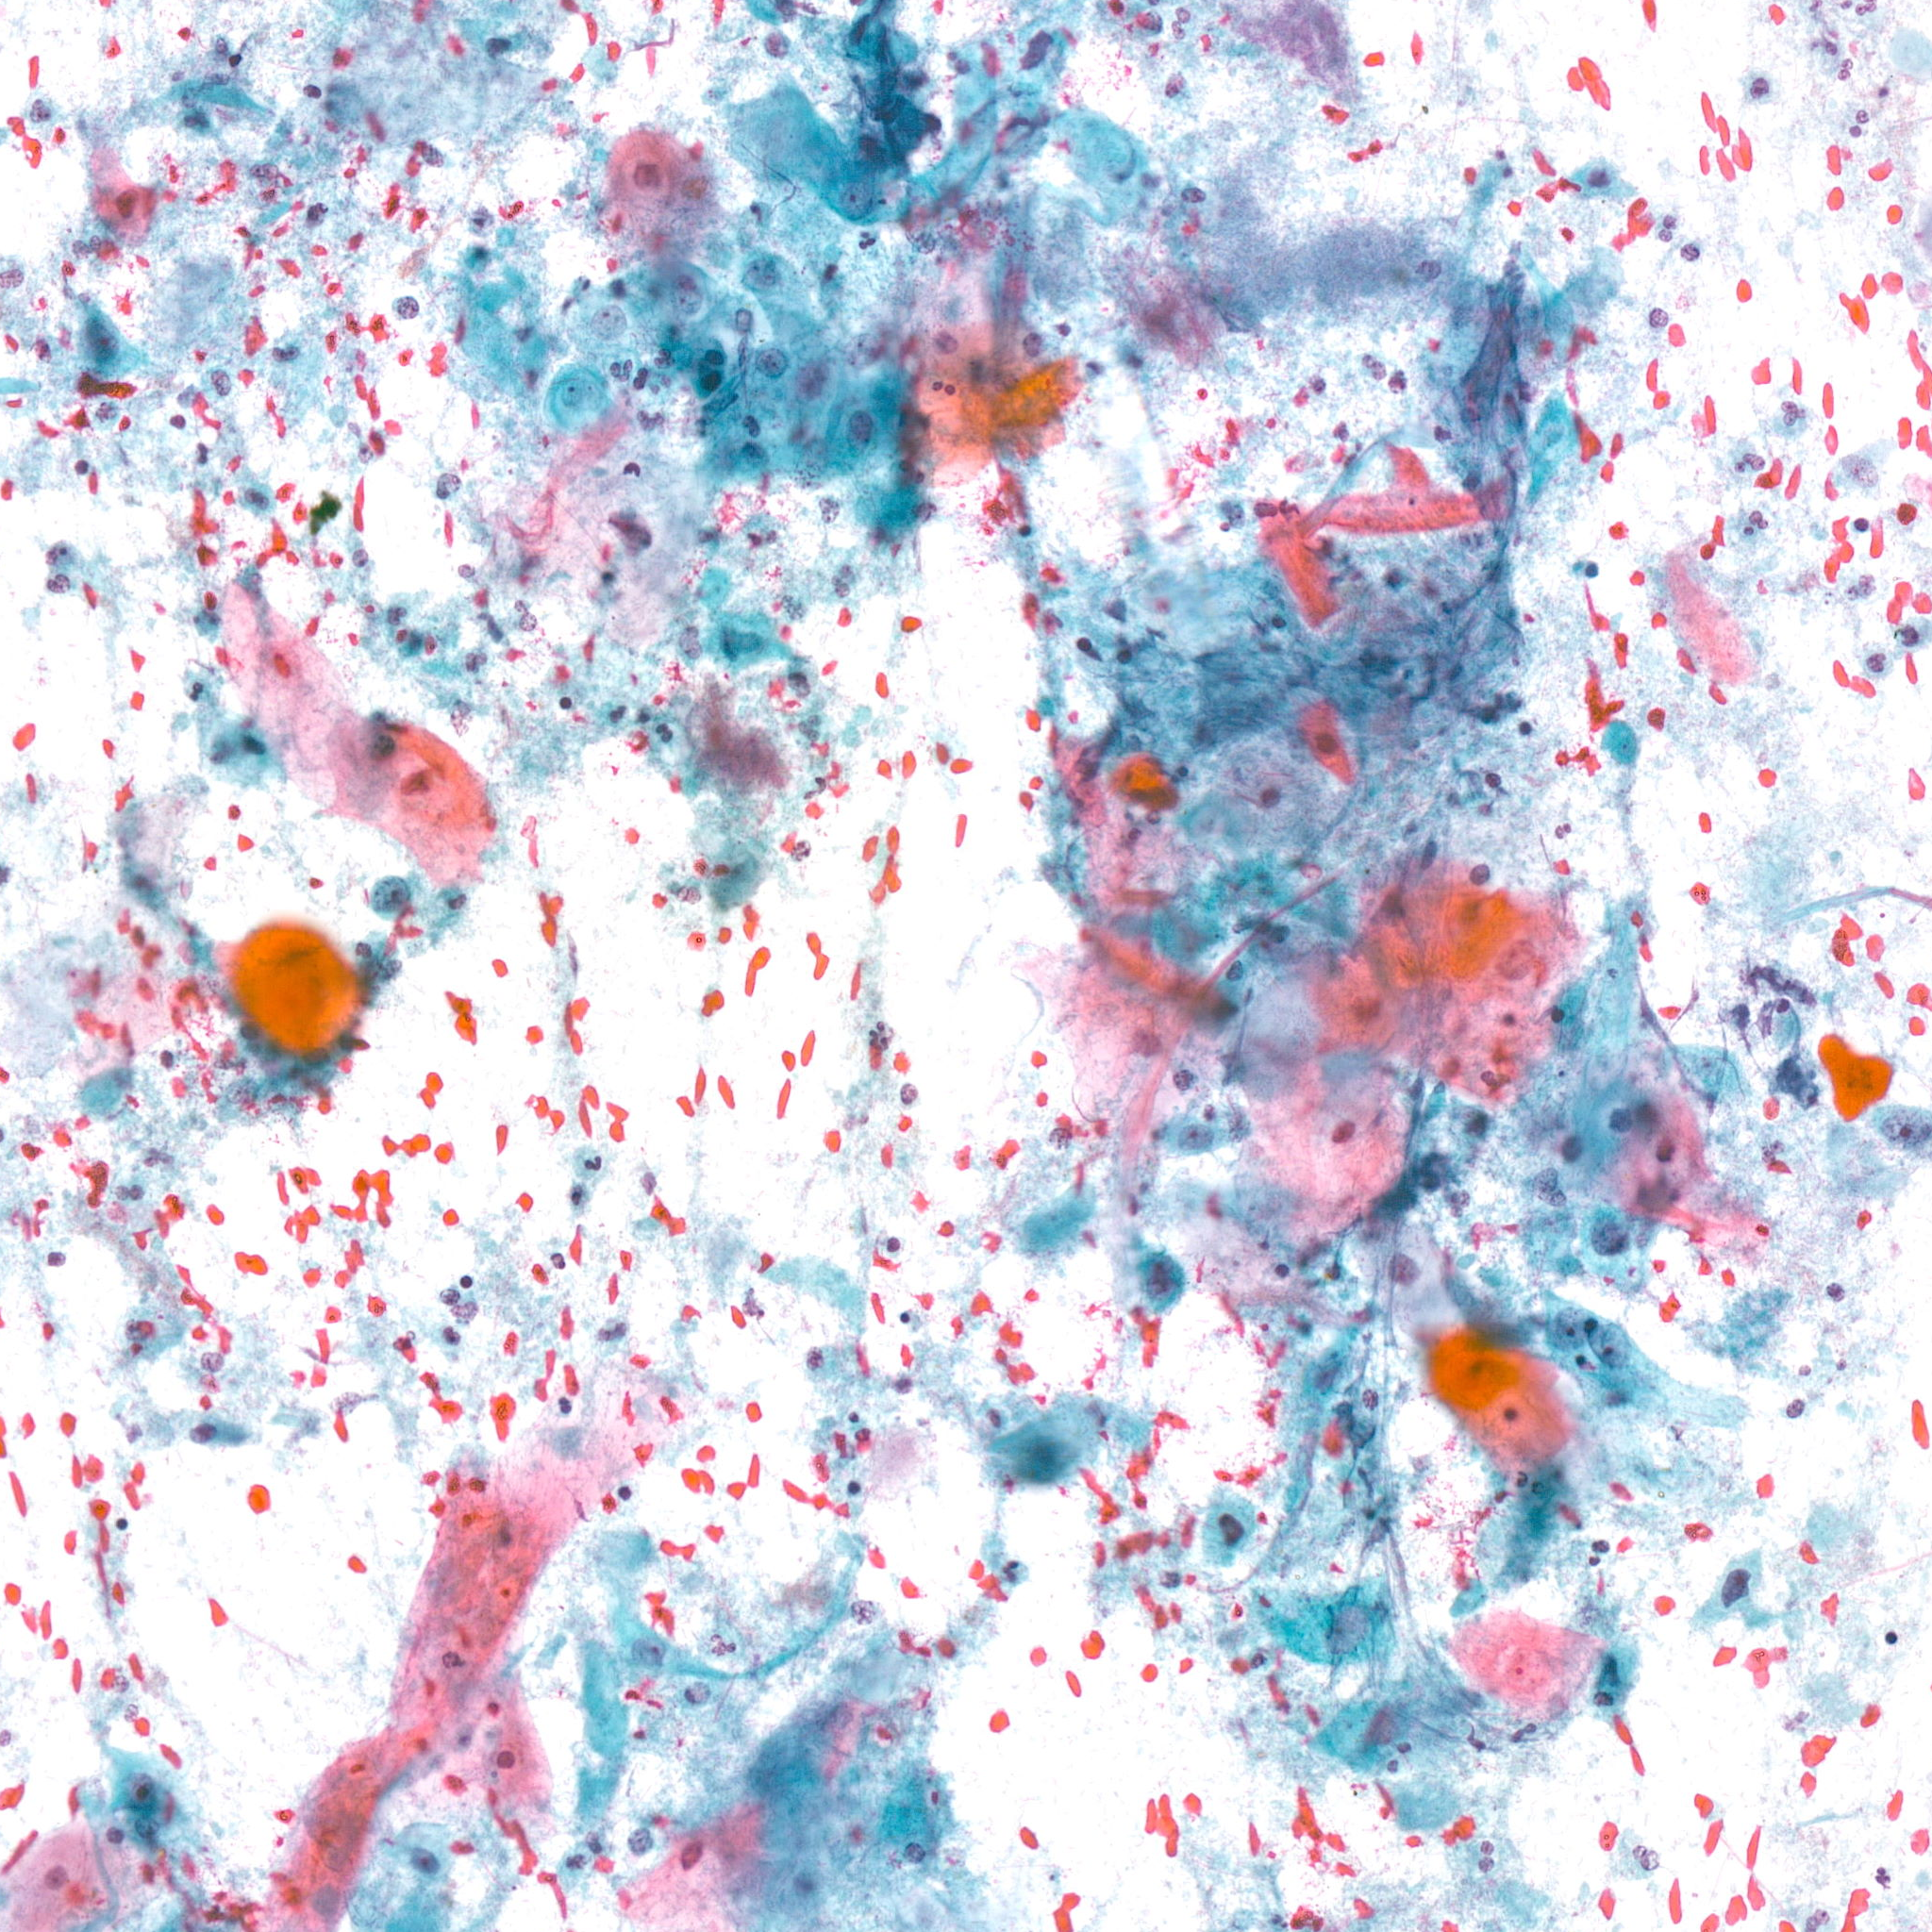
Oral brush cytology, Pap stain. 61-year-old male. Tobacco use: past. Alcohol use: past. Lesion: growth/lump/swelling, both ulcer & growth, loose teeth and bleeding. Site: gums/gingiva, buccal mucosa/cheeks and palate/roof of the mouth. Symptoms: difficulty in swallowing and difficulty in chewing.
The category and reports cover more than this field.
Cytological category of the sample: IV of IV, malignant cells.
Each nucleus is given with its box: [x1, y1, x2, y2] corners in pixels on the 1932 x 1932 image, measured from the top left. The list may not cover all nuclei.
Nuclei: [840, 182, 871, 218]; [115, 190, 136, 218]; [745, 261, 780, 290]; [671, 276, 702, 314]; [734, 308, 754, 332]; [591, 305, 627, 340]; [1023, 333, 1042, 357]; [756, 349, 786, 376]; [561, 383, 581, 405]; [848, 410, 874, 446]; [1316, 733, 1336, 754]; [371, 733, 395, 759]; [400, 769, 429, 794]; [1258, 786, 1281, 808]; [1493, 941, 1535, 979]; [1173, 1069, 1195, 1091]; [1609, 1108, 1634, 1133]; [1331, 1122, 1356, 1143]; [1590, 1221, 1628, 1256]; [1391, 1254, 1420, 1286]; [1588, 1324, 1630, 1367]; [1217, 1513, 1244, 1546]; [683, 1683, 709, 1703]; [497, 1752, 514, 1769]; [134, 1816, 158, 1838]; [628, 1829, 653, 1855]; [905, 1842, 924, 1861]; [410, 1848, 441, 1873]; [44, 1867, 69, 1890]
Patient's initial cytology report: Squamous cell carcinoma.
Review of this slide: Malignant cells, SCC.